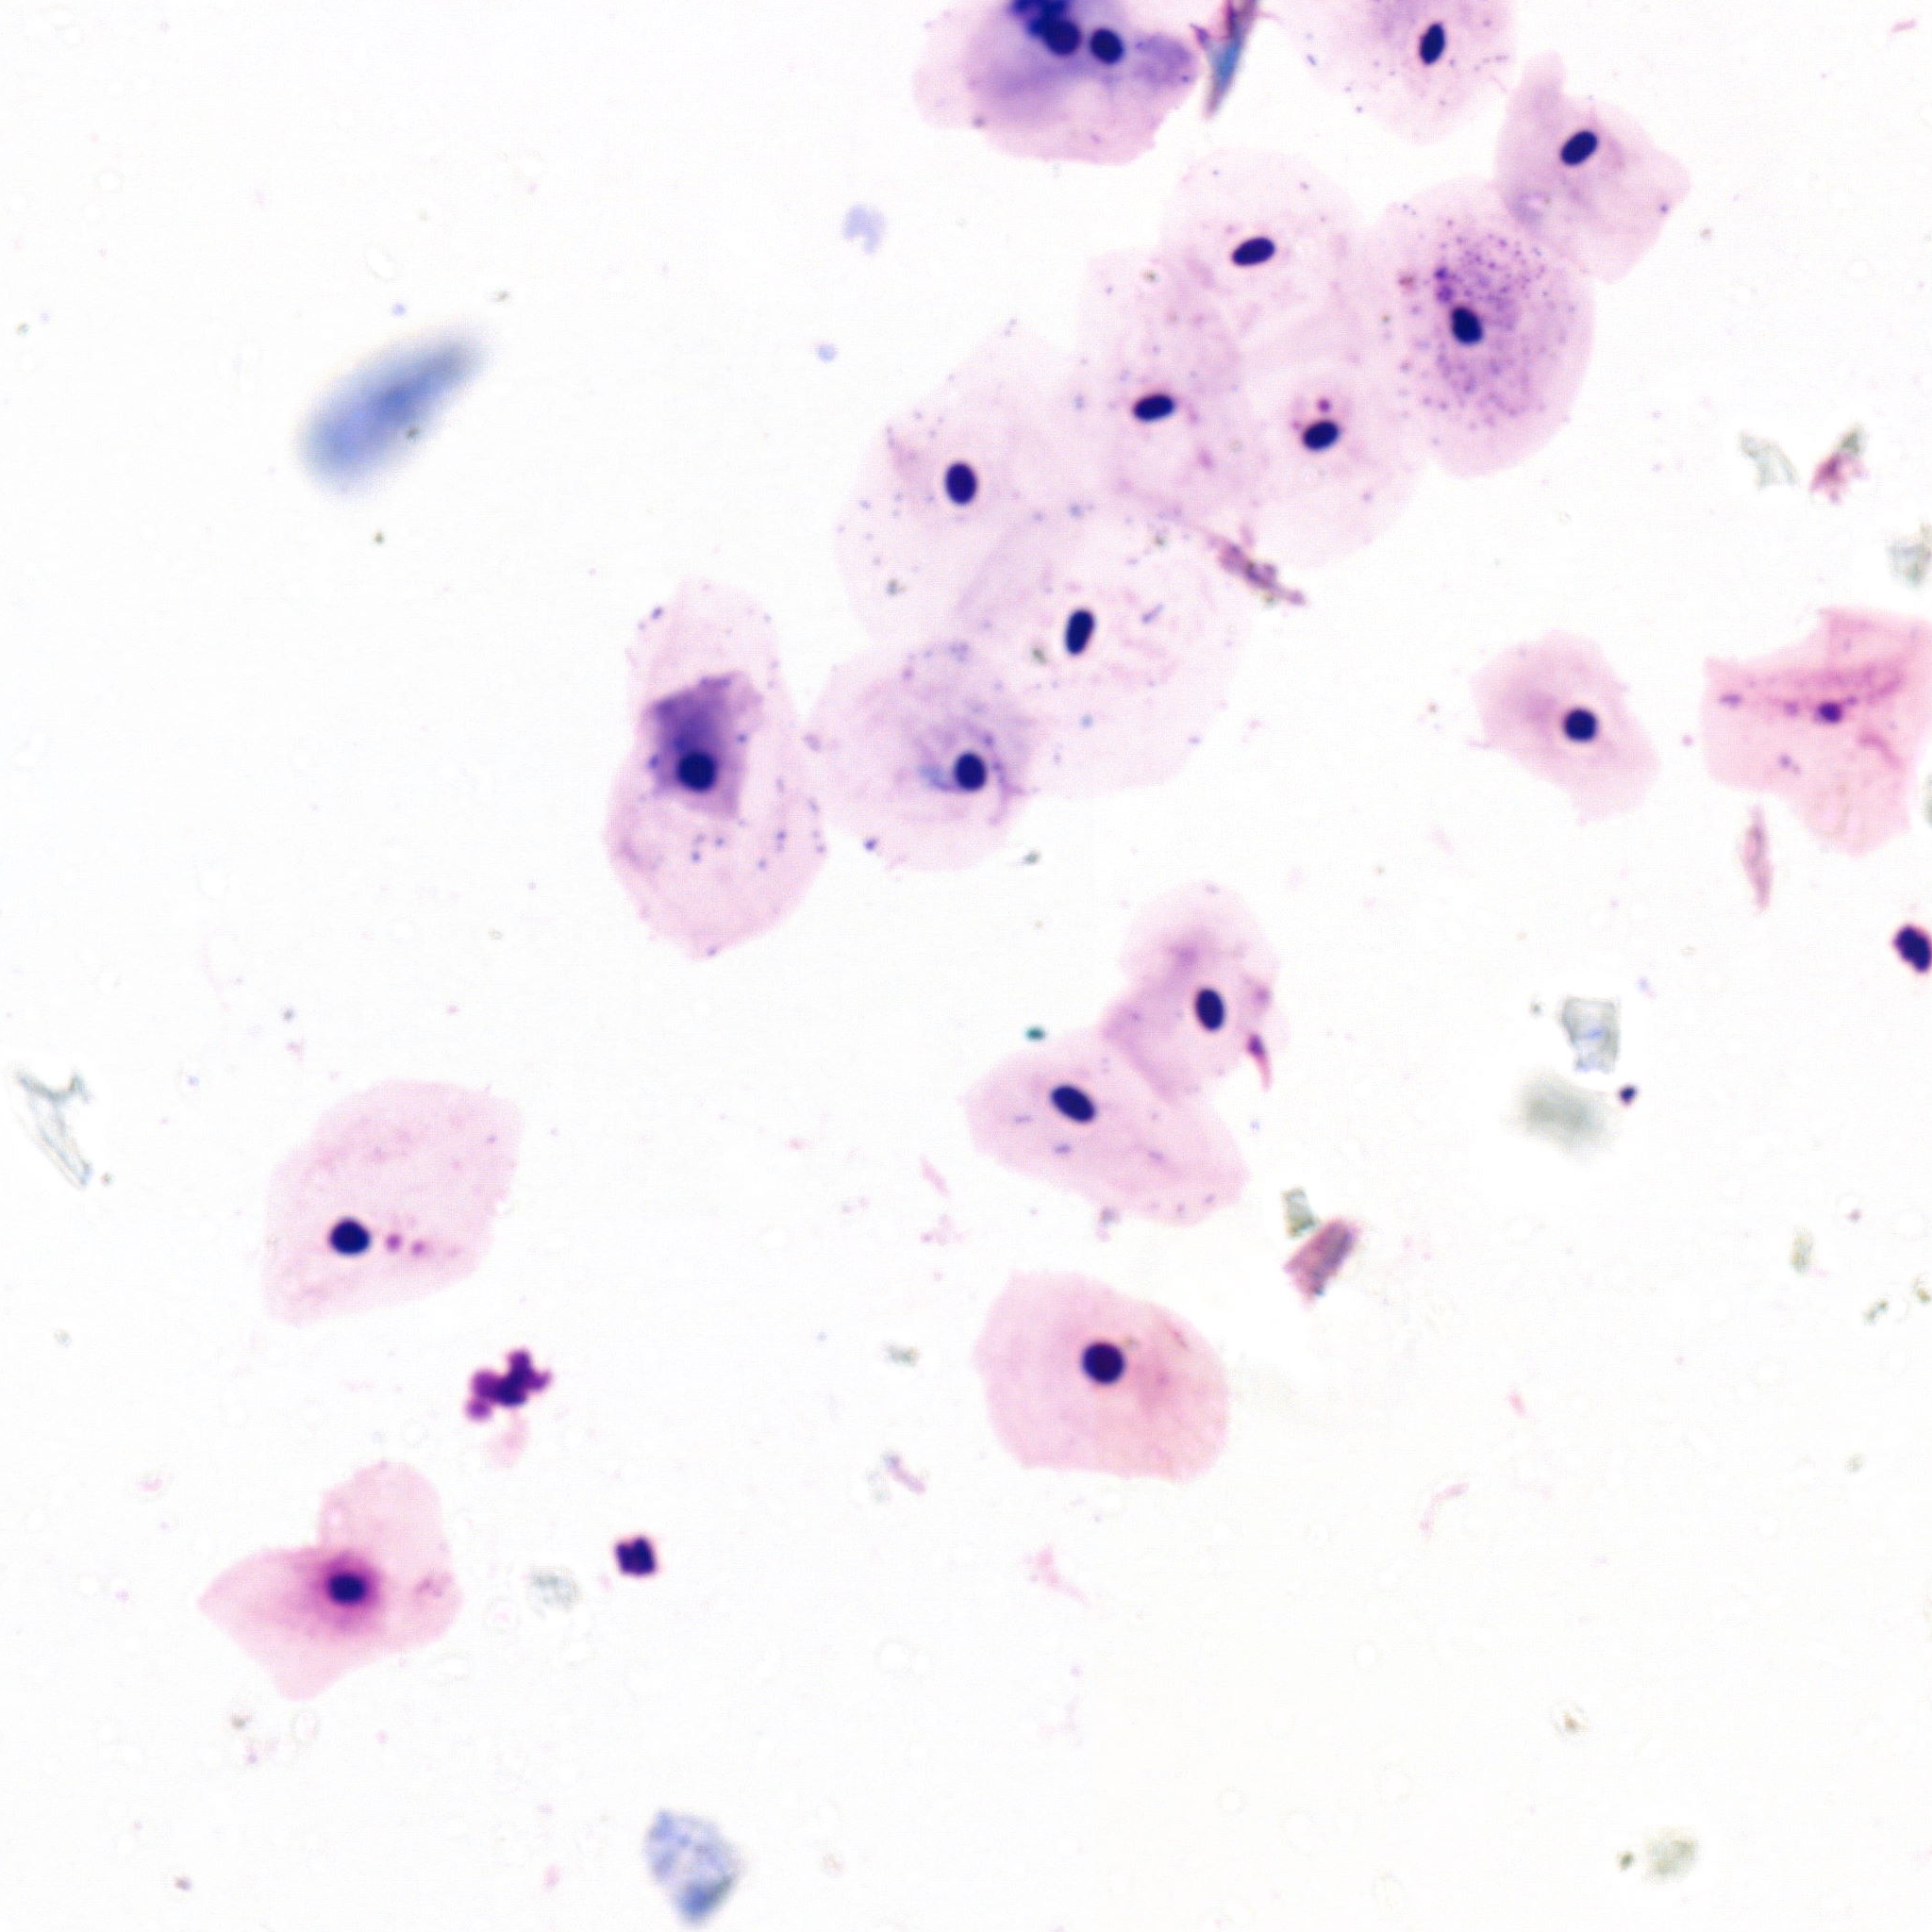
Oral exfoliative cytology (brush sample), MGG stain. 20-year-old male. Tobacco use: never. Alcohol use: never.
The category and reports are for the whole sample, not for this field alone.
Cytological category of the sample: I of IV, normal or benign squamous epithelial cells, no cytological atypia.
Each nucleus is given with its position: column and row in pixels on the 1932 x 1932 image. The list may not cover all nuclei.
Nuclei: column 1433, row 43; column 1106, row 47; column 1579, row 148; column 1254, row 252; column 1467, row 326; column 1155, row 407; column 1320, row 436; column 961, row 485; column 1081, row 633; column 1831, row 711; column 1582, row 726; column 697, row 772; column 970, row 773; column 1912, row 948; column 1211, row 1010; column 1073, row 1104; column 350, row 1237; column 1104, row 1362; column 348, row 1588
Patient's initial cytology report: Normal.
Review of this slide: Normal.